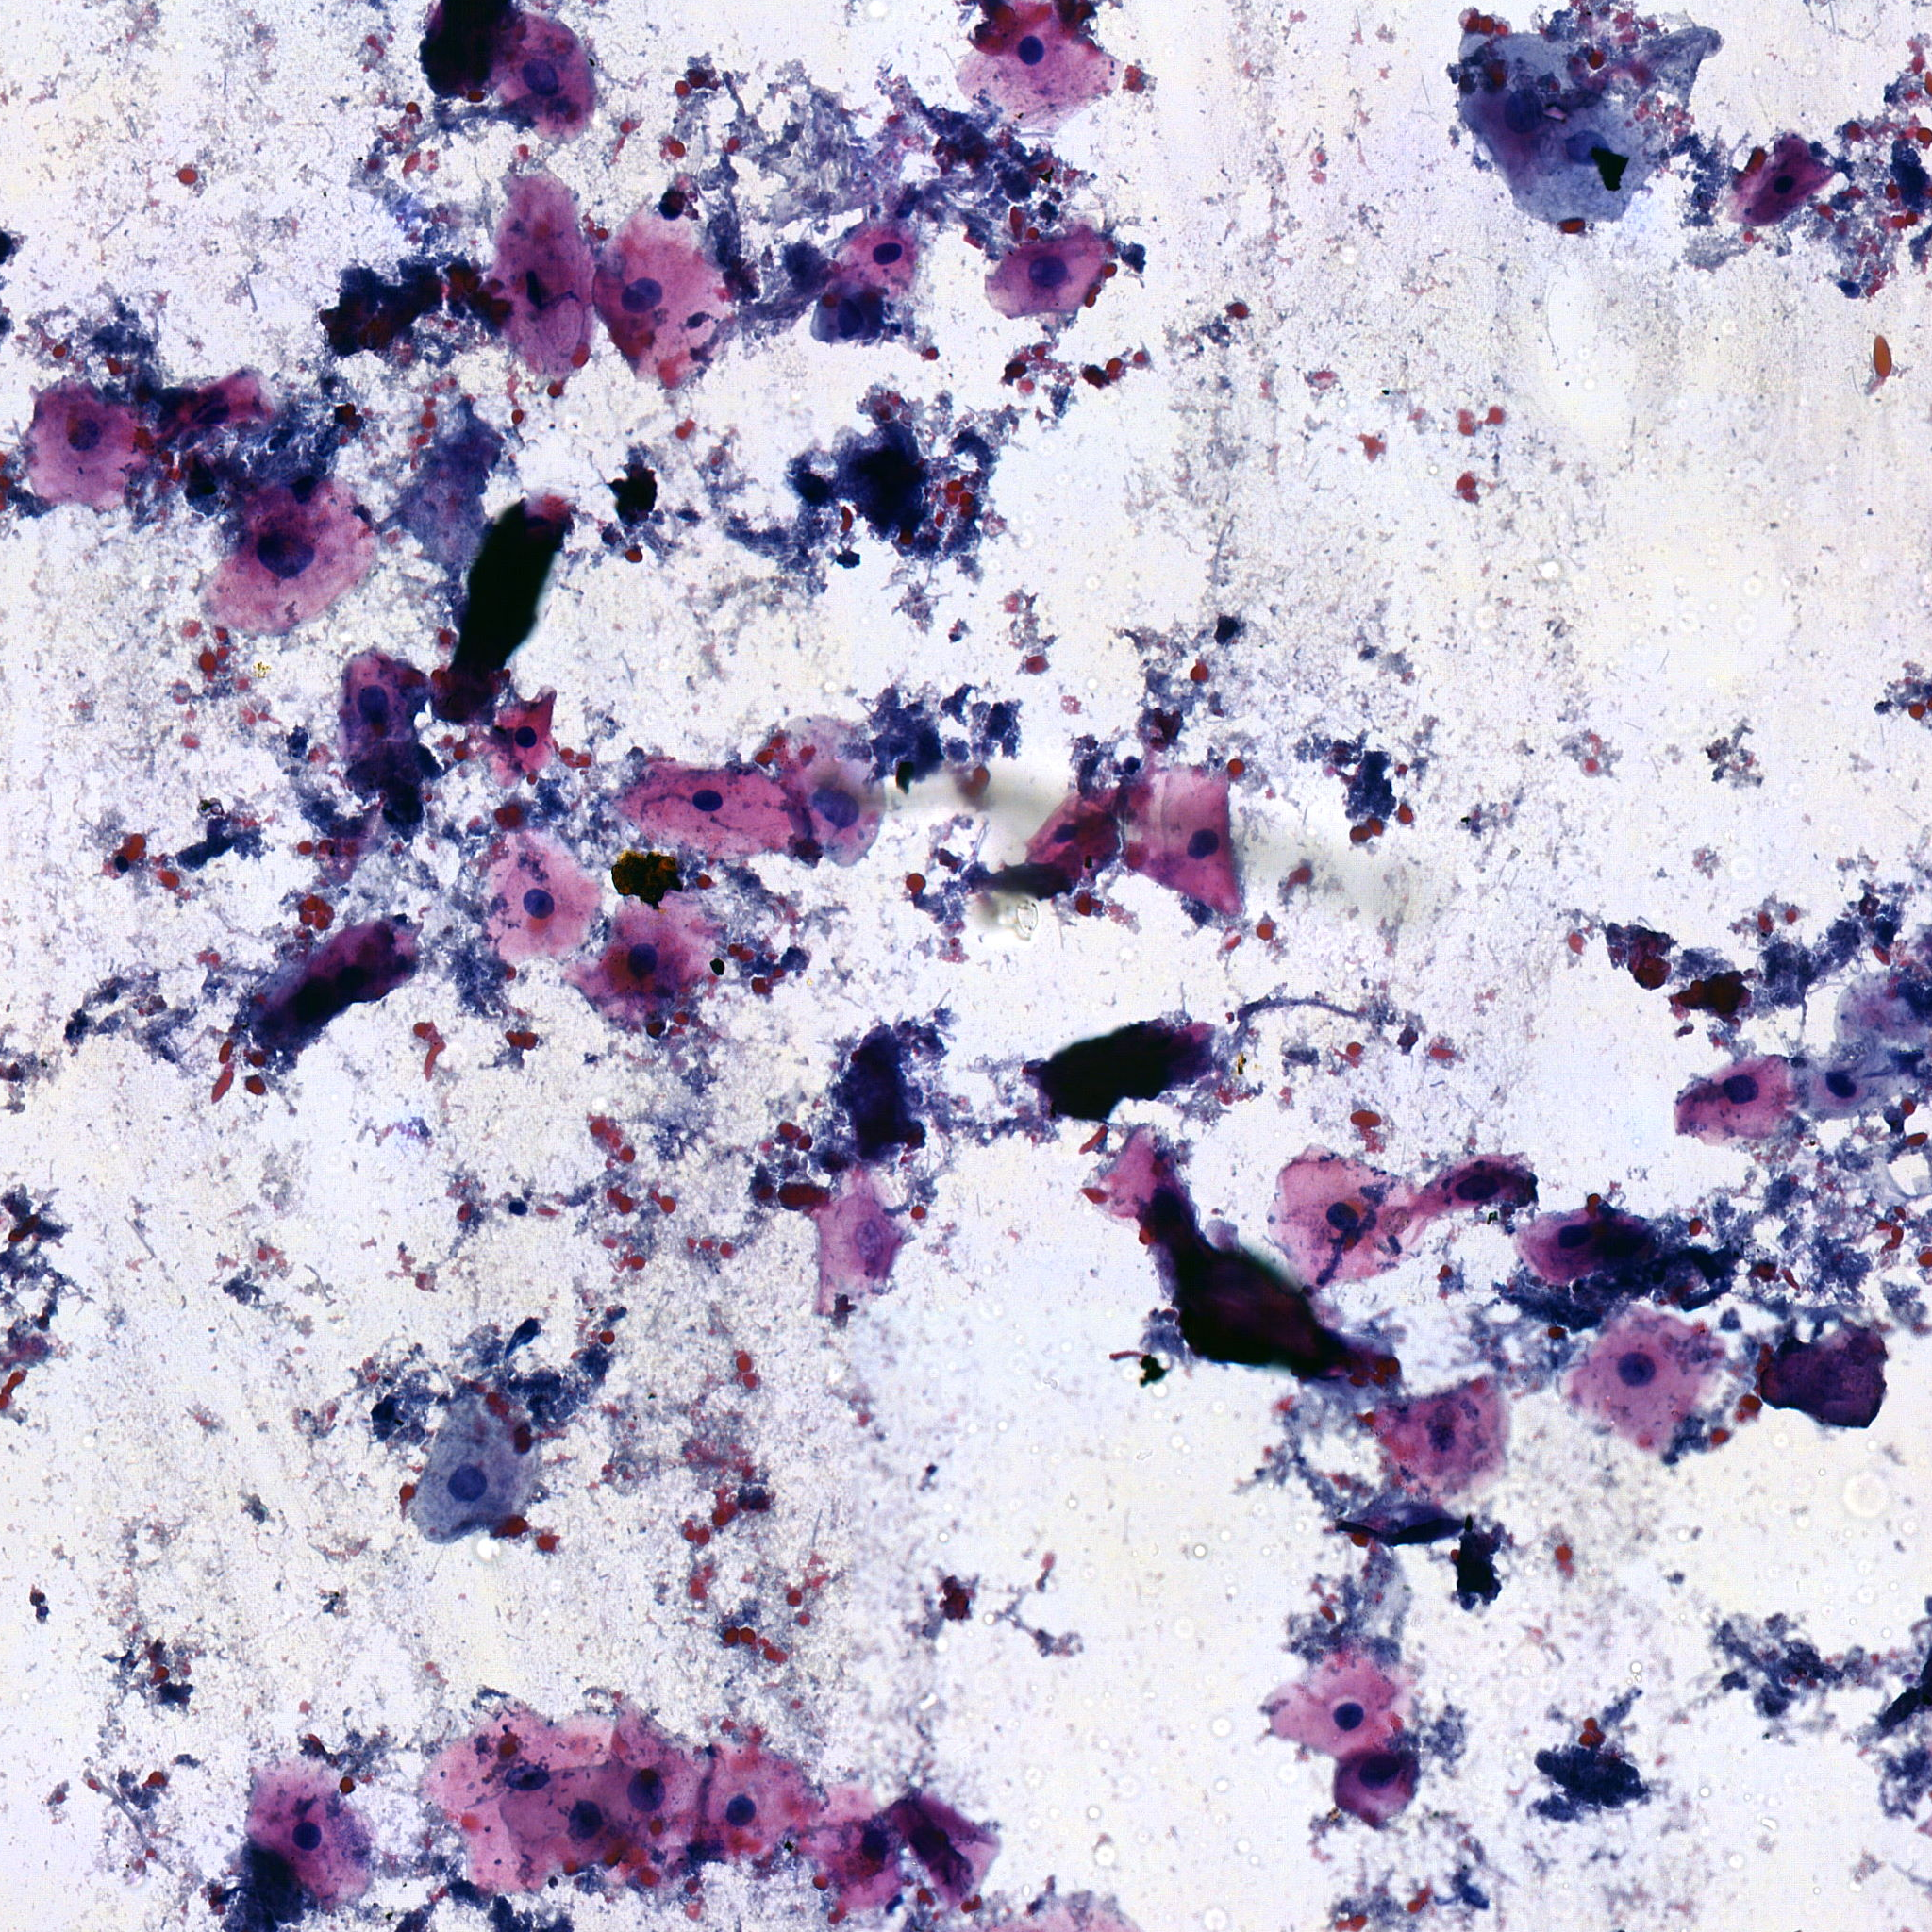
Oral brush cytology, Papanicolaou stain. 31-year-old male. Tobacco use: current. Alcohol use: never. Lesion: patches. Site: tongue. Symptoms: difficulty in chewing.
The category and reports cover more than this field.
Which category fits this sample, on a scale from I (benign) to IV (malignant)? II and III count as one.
Category I: benign squamous cells without atypia.
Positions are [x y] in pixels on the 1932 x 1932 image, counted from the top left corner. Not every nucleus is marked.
Nuclei: [1030 50]; [541 78]; [1524 110]; [1588 148]; [1784 184]; [888 253]; [1049 272]; [537 290]; [641 295]; [84 435]; [286 555]; [373 705]; [526 737]; [707 801]; [834 807]; [1068 833]; [1204 843]; [538 903]; [642 961]; [1842 1084]; [1740 1089]; [1477 1189]; [1343 1216]; [1575 1236]; [1637 1369]; [1443 1438]; [467 1482]; [1349 1715]; [1381 1773]; [527 1778]; [646 1790]; [741 1810]; [586 1820]; [307 1835]; [875 1844]
Patient's initial cytology report: Normal.
Review of this slide: NILM.